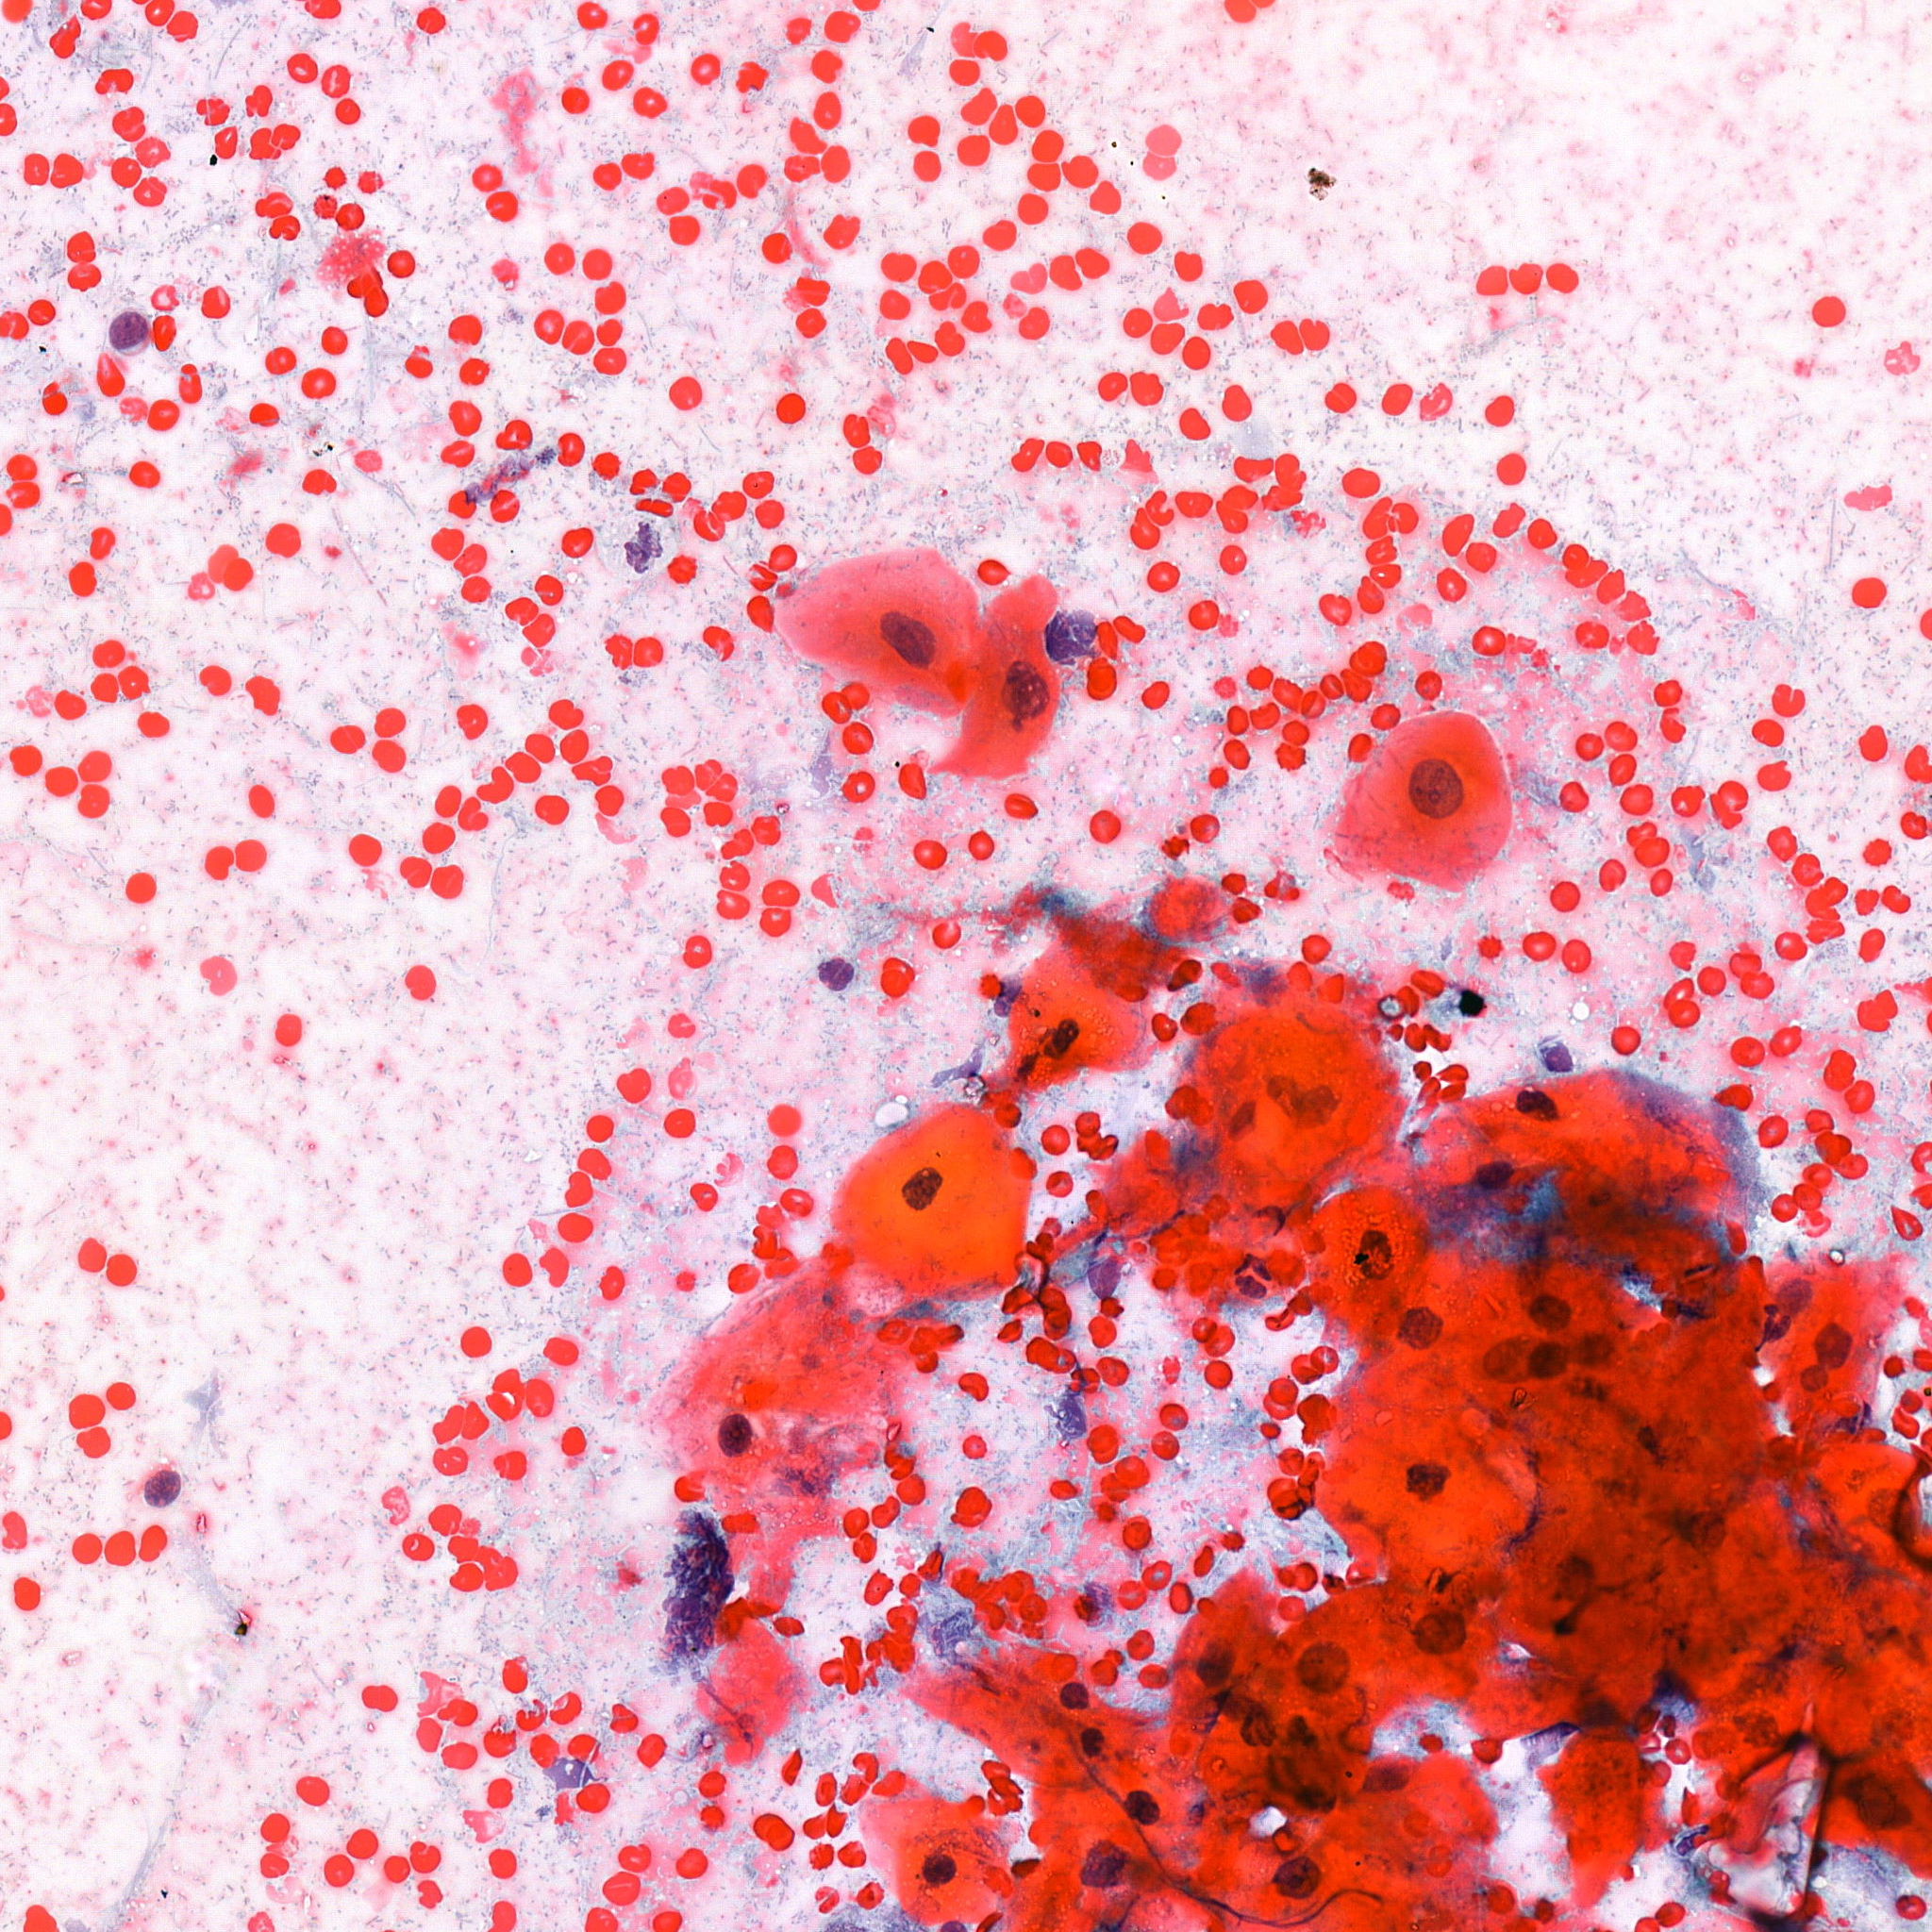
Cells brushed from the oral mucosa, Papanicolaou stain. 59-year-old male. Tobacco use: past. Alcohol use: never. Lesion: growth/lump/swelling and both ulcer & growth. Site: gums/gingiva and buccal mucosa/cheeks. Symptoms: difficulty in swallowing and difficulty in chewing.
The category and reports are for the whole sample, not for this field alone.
Sample category IV (scale I to IV): malignant cells.
First report, for the patient: Squamous cell carcinoma.
Second report, for this slide: Cell quantity adequate, SCC.
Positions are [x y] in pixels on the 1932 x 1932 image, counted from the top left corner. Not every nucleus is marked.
Nuclei: [908 640]; [1026 695]; [1436 788]; [1536 1105]; [1493 1175]; [922 1189]; [1420 1328]; [1833 1346]; [1515 1360]; [736 1434]; [1427 1481]; [1705 1532]; [1440 1632]; [1215 1665]; [1322 1668]; [1074 1695]; [1258 1727]; [1092 1742]; [1283 1773]; [1387 1776]; [1876 1802]; [1141 1807]; [1104 1864]; [939 1869]; [1297 1877]